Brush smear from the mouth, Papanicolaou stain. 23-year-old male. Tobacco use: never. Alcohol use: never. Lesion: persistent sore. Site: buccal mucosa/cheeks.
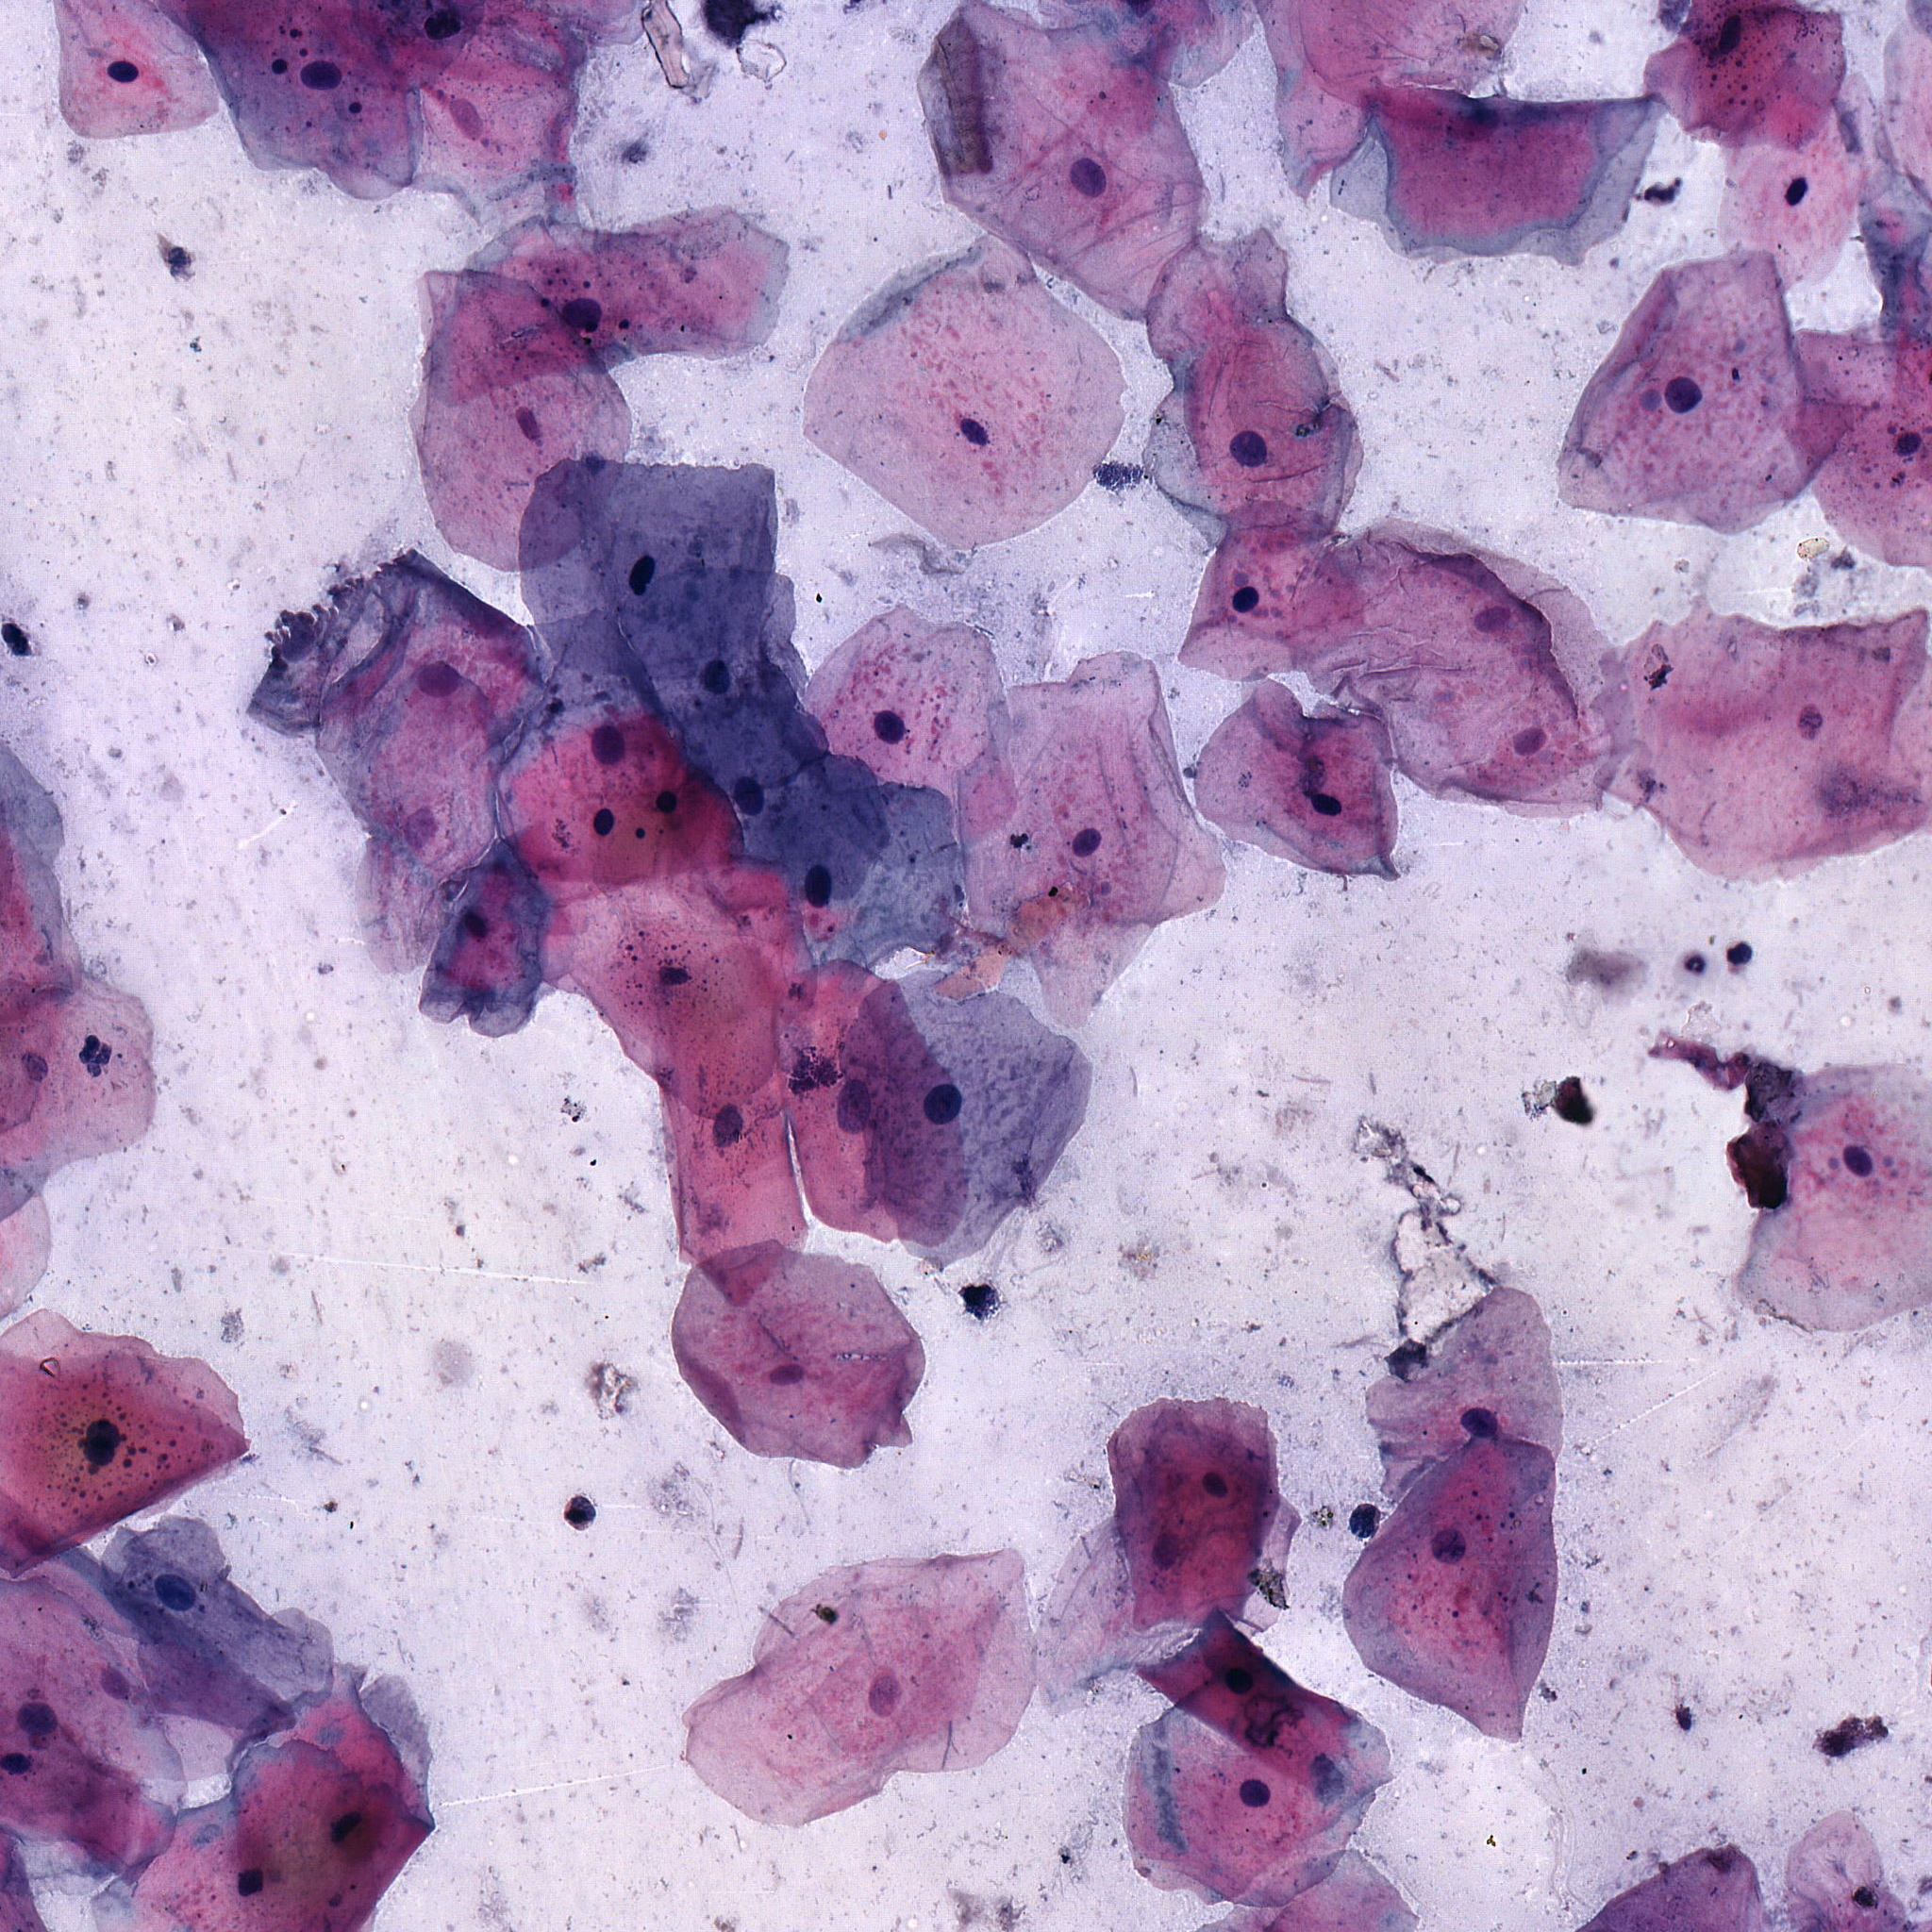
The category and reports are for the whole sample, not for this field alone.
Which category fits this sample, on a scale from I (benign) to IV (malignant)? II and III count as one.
Category I: normal or benign squamous epithelial cells, no cytological atypia.
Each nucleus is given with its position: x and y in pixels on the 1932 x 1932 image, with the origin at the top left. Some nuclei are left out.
Nuclei: x=443, y=24; x=1730, y=35; x=123, y=72; x=321, y=75; x=466, y=119; x=1482, y=124; x=1088, y=178; x=1796, y=191; x=581, y=315; x=1684, y=395; x=528, y=423; x=974, y=432; x=1907, y=445; x=1249, y=449; x=642, y=575; x=1246, y=600; x=1492, y=620; x=716, y=676; x=439, y=678; x=1810, y=723; x=890, y=727; x=1530, y=741; x=608, y=744; x=749, y=796; x=666, y=801; x=1327, y=805; x=604, y=822; x=421, y=827; x=1087, y=842; x=818, y=886; x=477, y=925; x=675, y=976; x=35, y=1067; x=942, y=1104; x=854, y=1107; x=728, y=1125; x=1857, y=1161; x=787, y=1375; x=1479, y=1422; x=1215, y=1485; x=1449, y=1547; x=1165, y=1551; x=176, y=1593; x=1239, y=1681; x=115, y=1683; x=884, y=1694; x=37, y=1719; x=16, y=1764; x=1254, y=1794; x=347, y=1827; x=251, y=1882; x=1865, y=1898
Original report on the patient: Normal.
Later read of this slide: NILM.